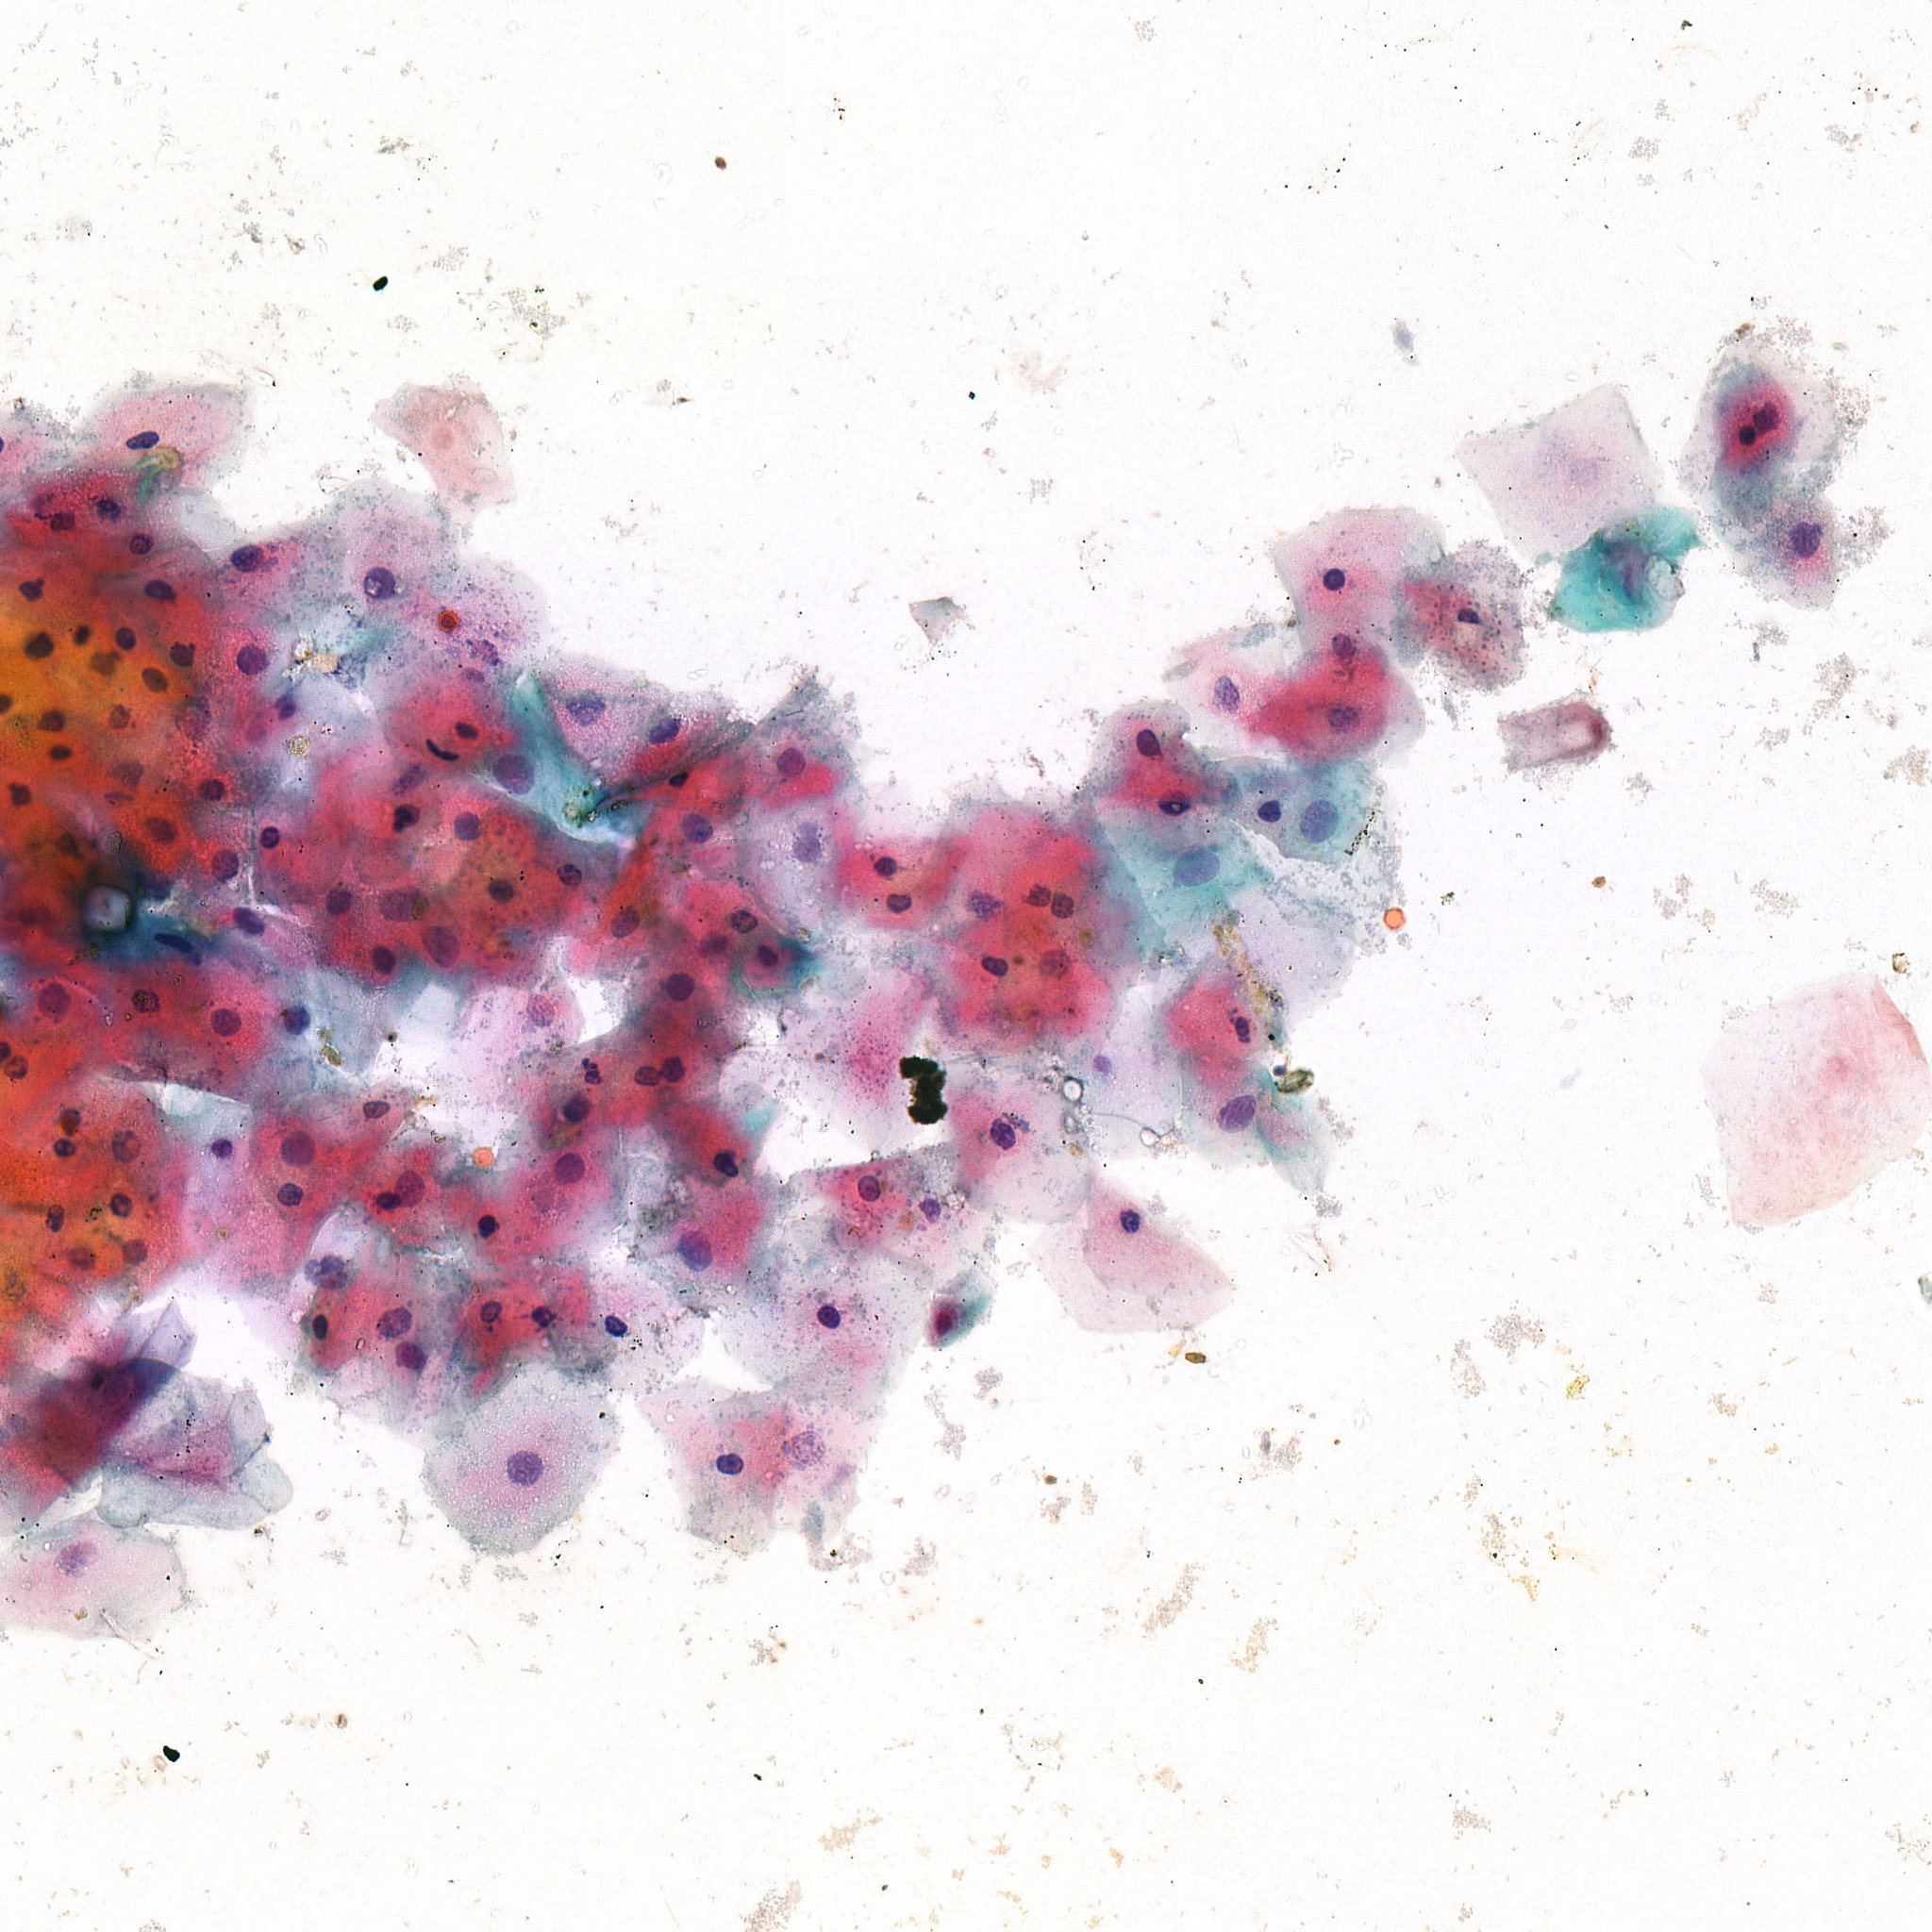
Oral exfoliative cytology (brush sample), Papanicolaou stain.
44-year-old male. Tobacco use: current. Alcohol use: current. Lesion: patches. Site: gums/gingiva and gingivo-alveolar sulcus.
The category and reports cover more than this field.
The sample was graded category I on a scale from I to IV: benign squamous cells without atypia.
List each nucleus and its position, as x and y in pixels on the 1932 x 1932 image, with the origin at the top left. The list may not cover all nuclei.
Nuclei: x=1766, y=417; x=142, y=441; x=62, y=522; x=1805, y=540; x=141, y=544; x=248, y=559; x=1334, y=579; x=380, y=584; x=31, y=590; x=160, y=591; x=1469, y=616; x=82, y=635; x=126, y=639; x=38, y=645; x=1342, y=650; x=182, y=655; x=252, y=661; x=155, y=680; x=1225, y=694; x=587, y=709; x=119, y=717; x=1343, y=721; x=52, y=722; x=665, y=731; x=1149, y=743; x=791, y=762; x=125, y=774; x=515, y=775; x=211, y=791; x=19, y=795; x=1174, y=802; x=1269, y=810; x=406, y=817; x=1320, y=822; x=466, y=826; x=698, y=828; x=160, y=829; x=225, y=866; x=885, y=867; x=1196, y=868; x=569, y=875; x=500, y=890; x=338, y=902; x=899, y=904; x=404, y=905; x=1063, y=906; x=984, y=907; x=743, y=921; x=248, y=922; x=625, y=922; x=714, y=945; x=440, y=947; x=767, y=955; x=382, y=960; x=995, y=966; x=680, y=987; x=146, y=1001; x=55, y=1003; x=540, y=1011; x=296, y=1021; x=225, y=1022; x=1103, y=1065; x=16, y=1067; x=674, y=1068; x=647, y=1076; x=576, y=1109; x=377, y=1110; x=1236, y=1113; x=1003, y=1133; x=126, y=1146; x=299, y=1149; x=727, y=1164; x=570, y=1170; x=869, y=1188; x=409, y=1190; x=290, y=1195; x=121, y=1206; x=930, y=1210; x=56, y=1218; x=1130, y=1221; x=488, y=1227; x=696, y=1251; x=134, y=1252; x=83, y=1258; x=325, y=1273; x=491, y=1313; x=542, y=1317; x=828, y=1317; x=945, y=1322; x=395, y=1324; x=616, y=1326; x=319, y=1326; x=410, y=1357; x=731, y=1465; x=525, y=1469; x=76, y=1558
Original report on the patient: Absence of atypical or abnormal cells.
Later read of this slide: Normal.